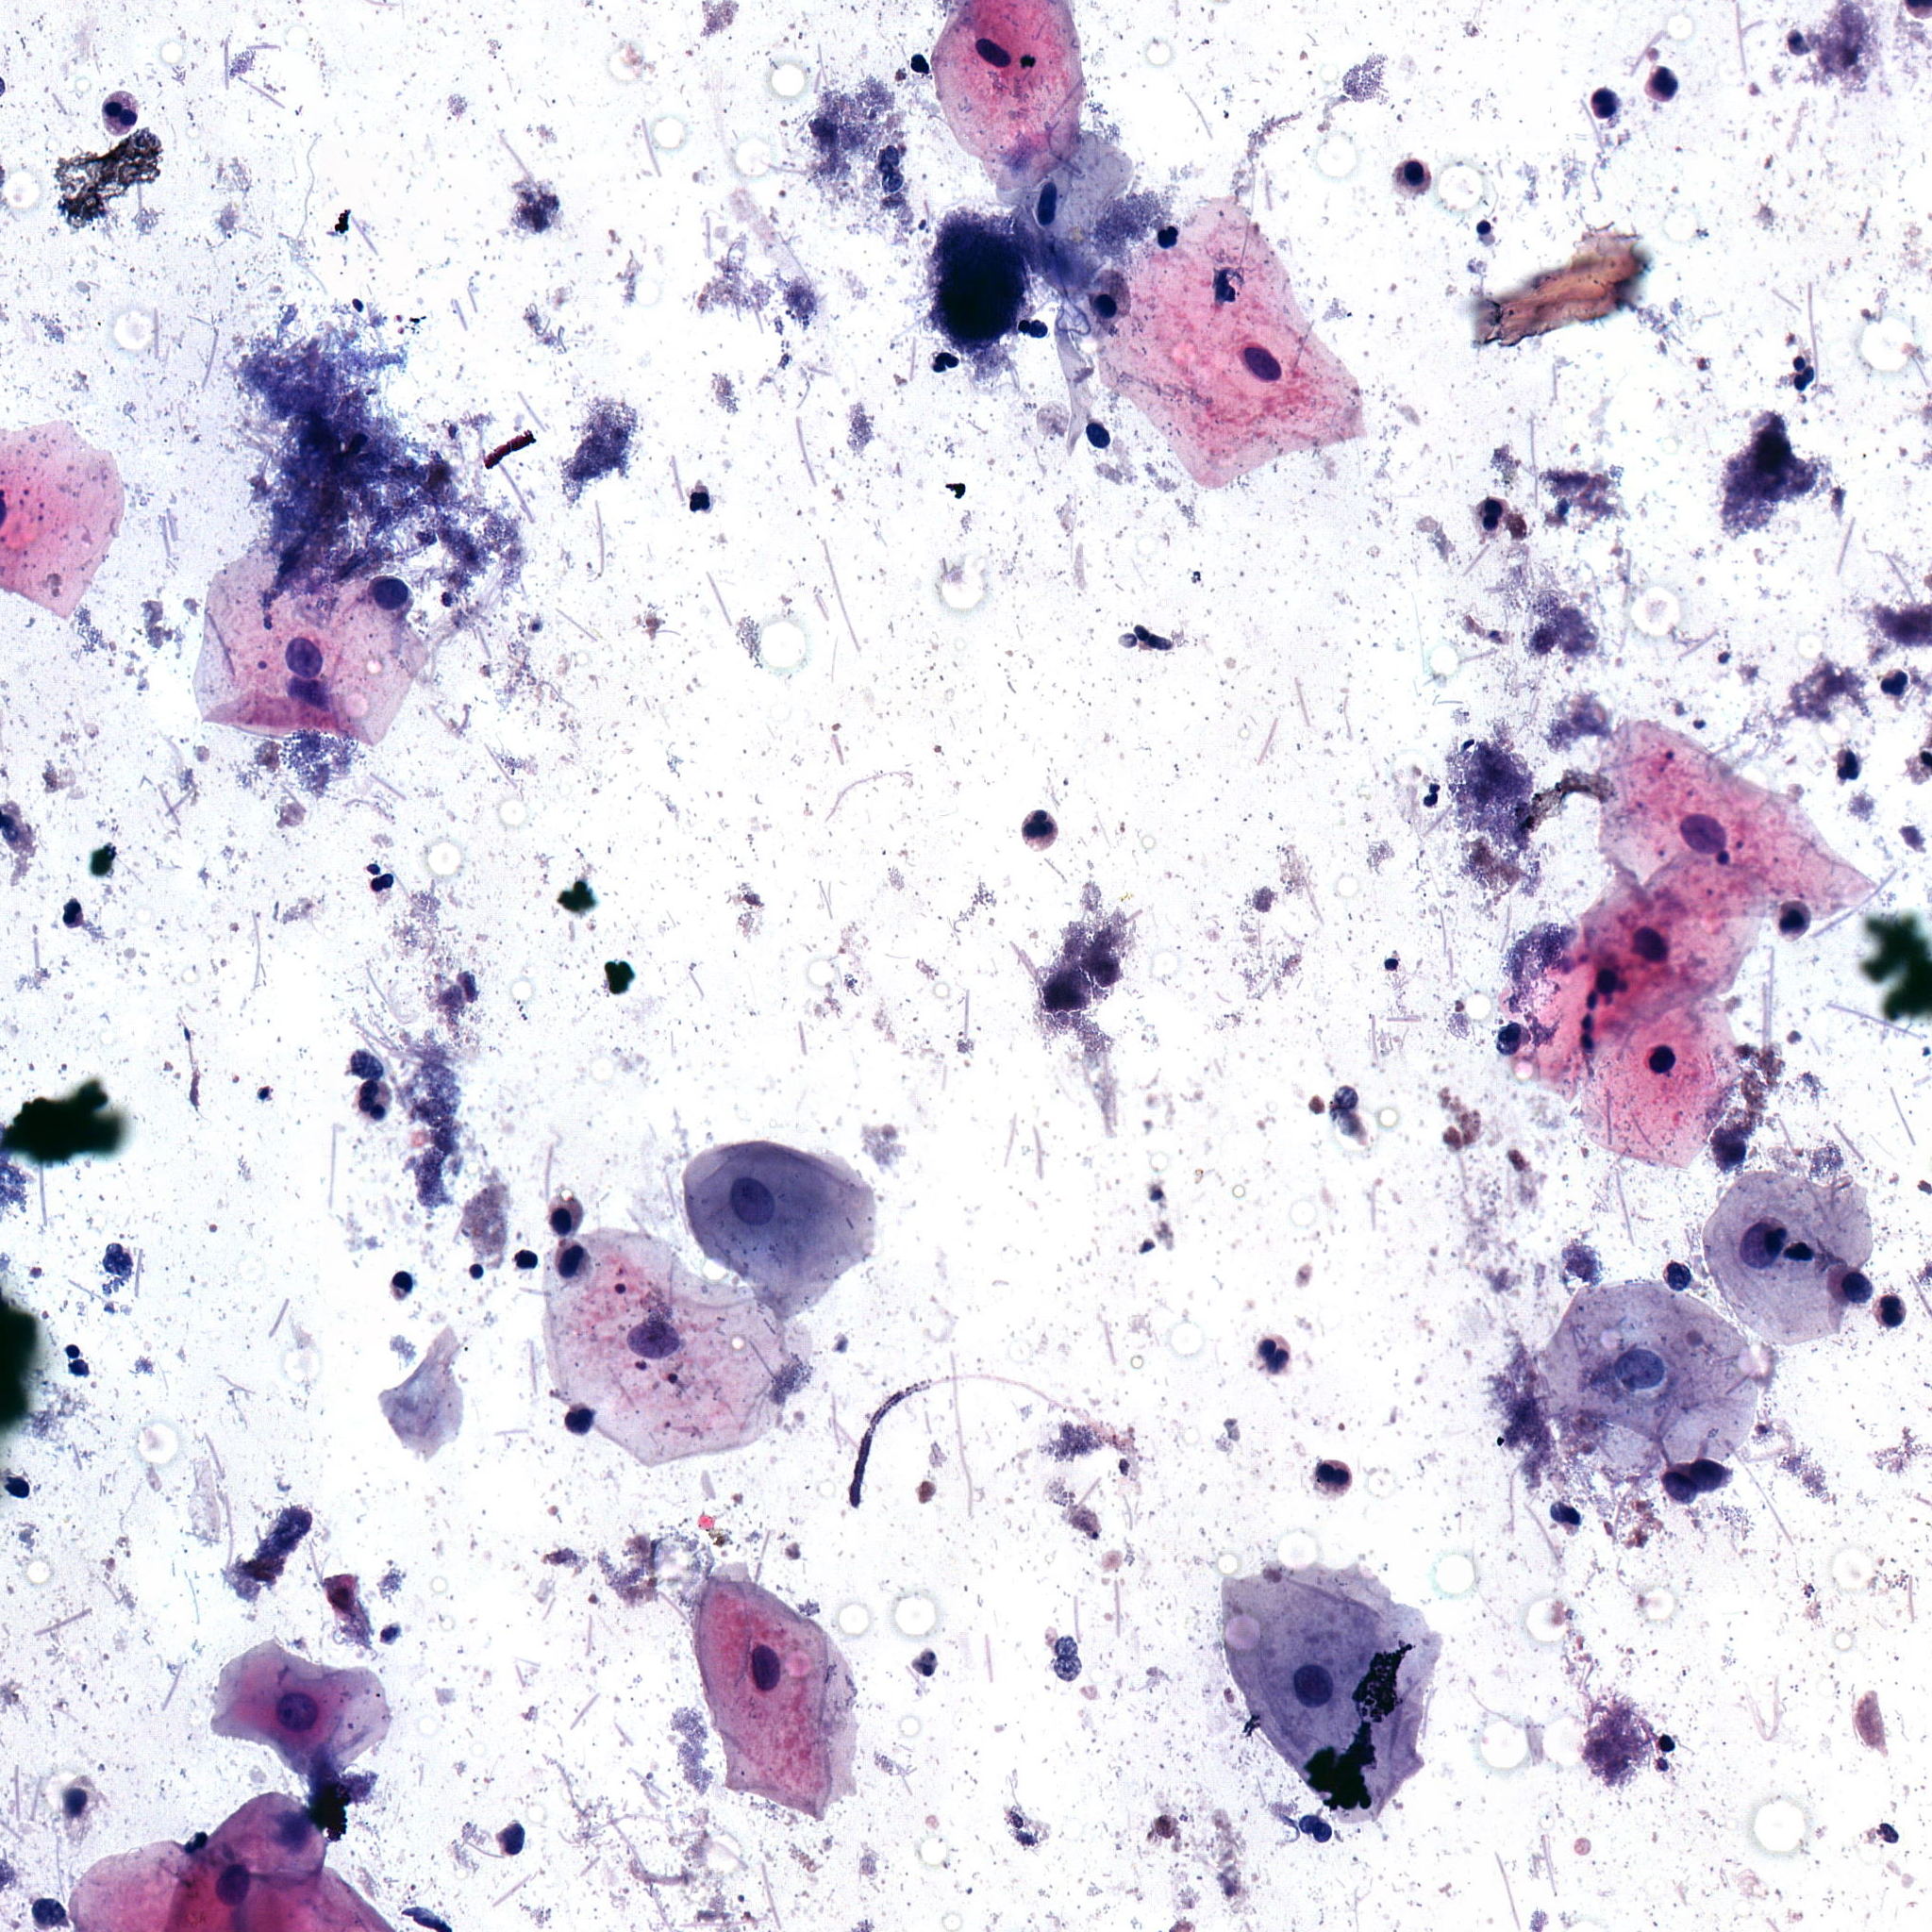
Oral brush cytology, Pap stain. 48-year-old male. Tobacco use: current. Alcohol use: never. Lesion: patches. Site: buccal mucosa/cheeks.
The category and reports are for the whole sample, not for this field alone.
The sample was graded category I on a scale from I to IV: normal or benign squamous epithelial cells, no cytological atypia.
Original report on the patient: Normal.
Later read of this slide: NILM.
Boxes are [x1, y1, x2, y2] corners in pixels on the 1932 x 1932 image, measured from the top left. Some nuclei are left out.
Nuclei: [976, 38, 1010, 70]; [1037, 182, 1057, 226]; [1243, 347, 1281, 379]; [287, 638, 322, 676]; [1680, 812, 1726, 852]; [1635, 927, 1667, 961]; [1649, 1045, 1674, 1073]; [732, 1177, 775, 1224]; [1740, 1217, 1787, 1268]; [628, 1320, 680, 1357]; [1616, 1350, 1663, 1388]; [752, 1646, 780, 1690]; [1295, 1665, 1333, 1707]; [278, 1692, 317, 1730]; [215, 1864, 251, 1907]